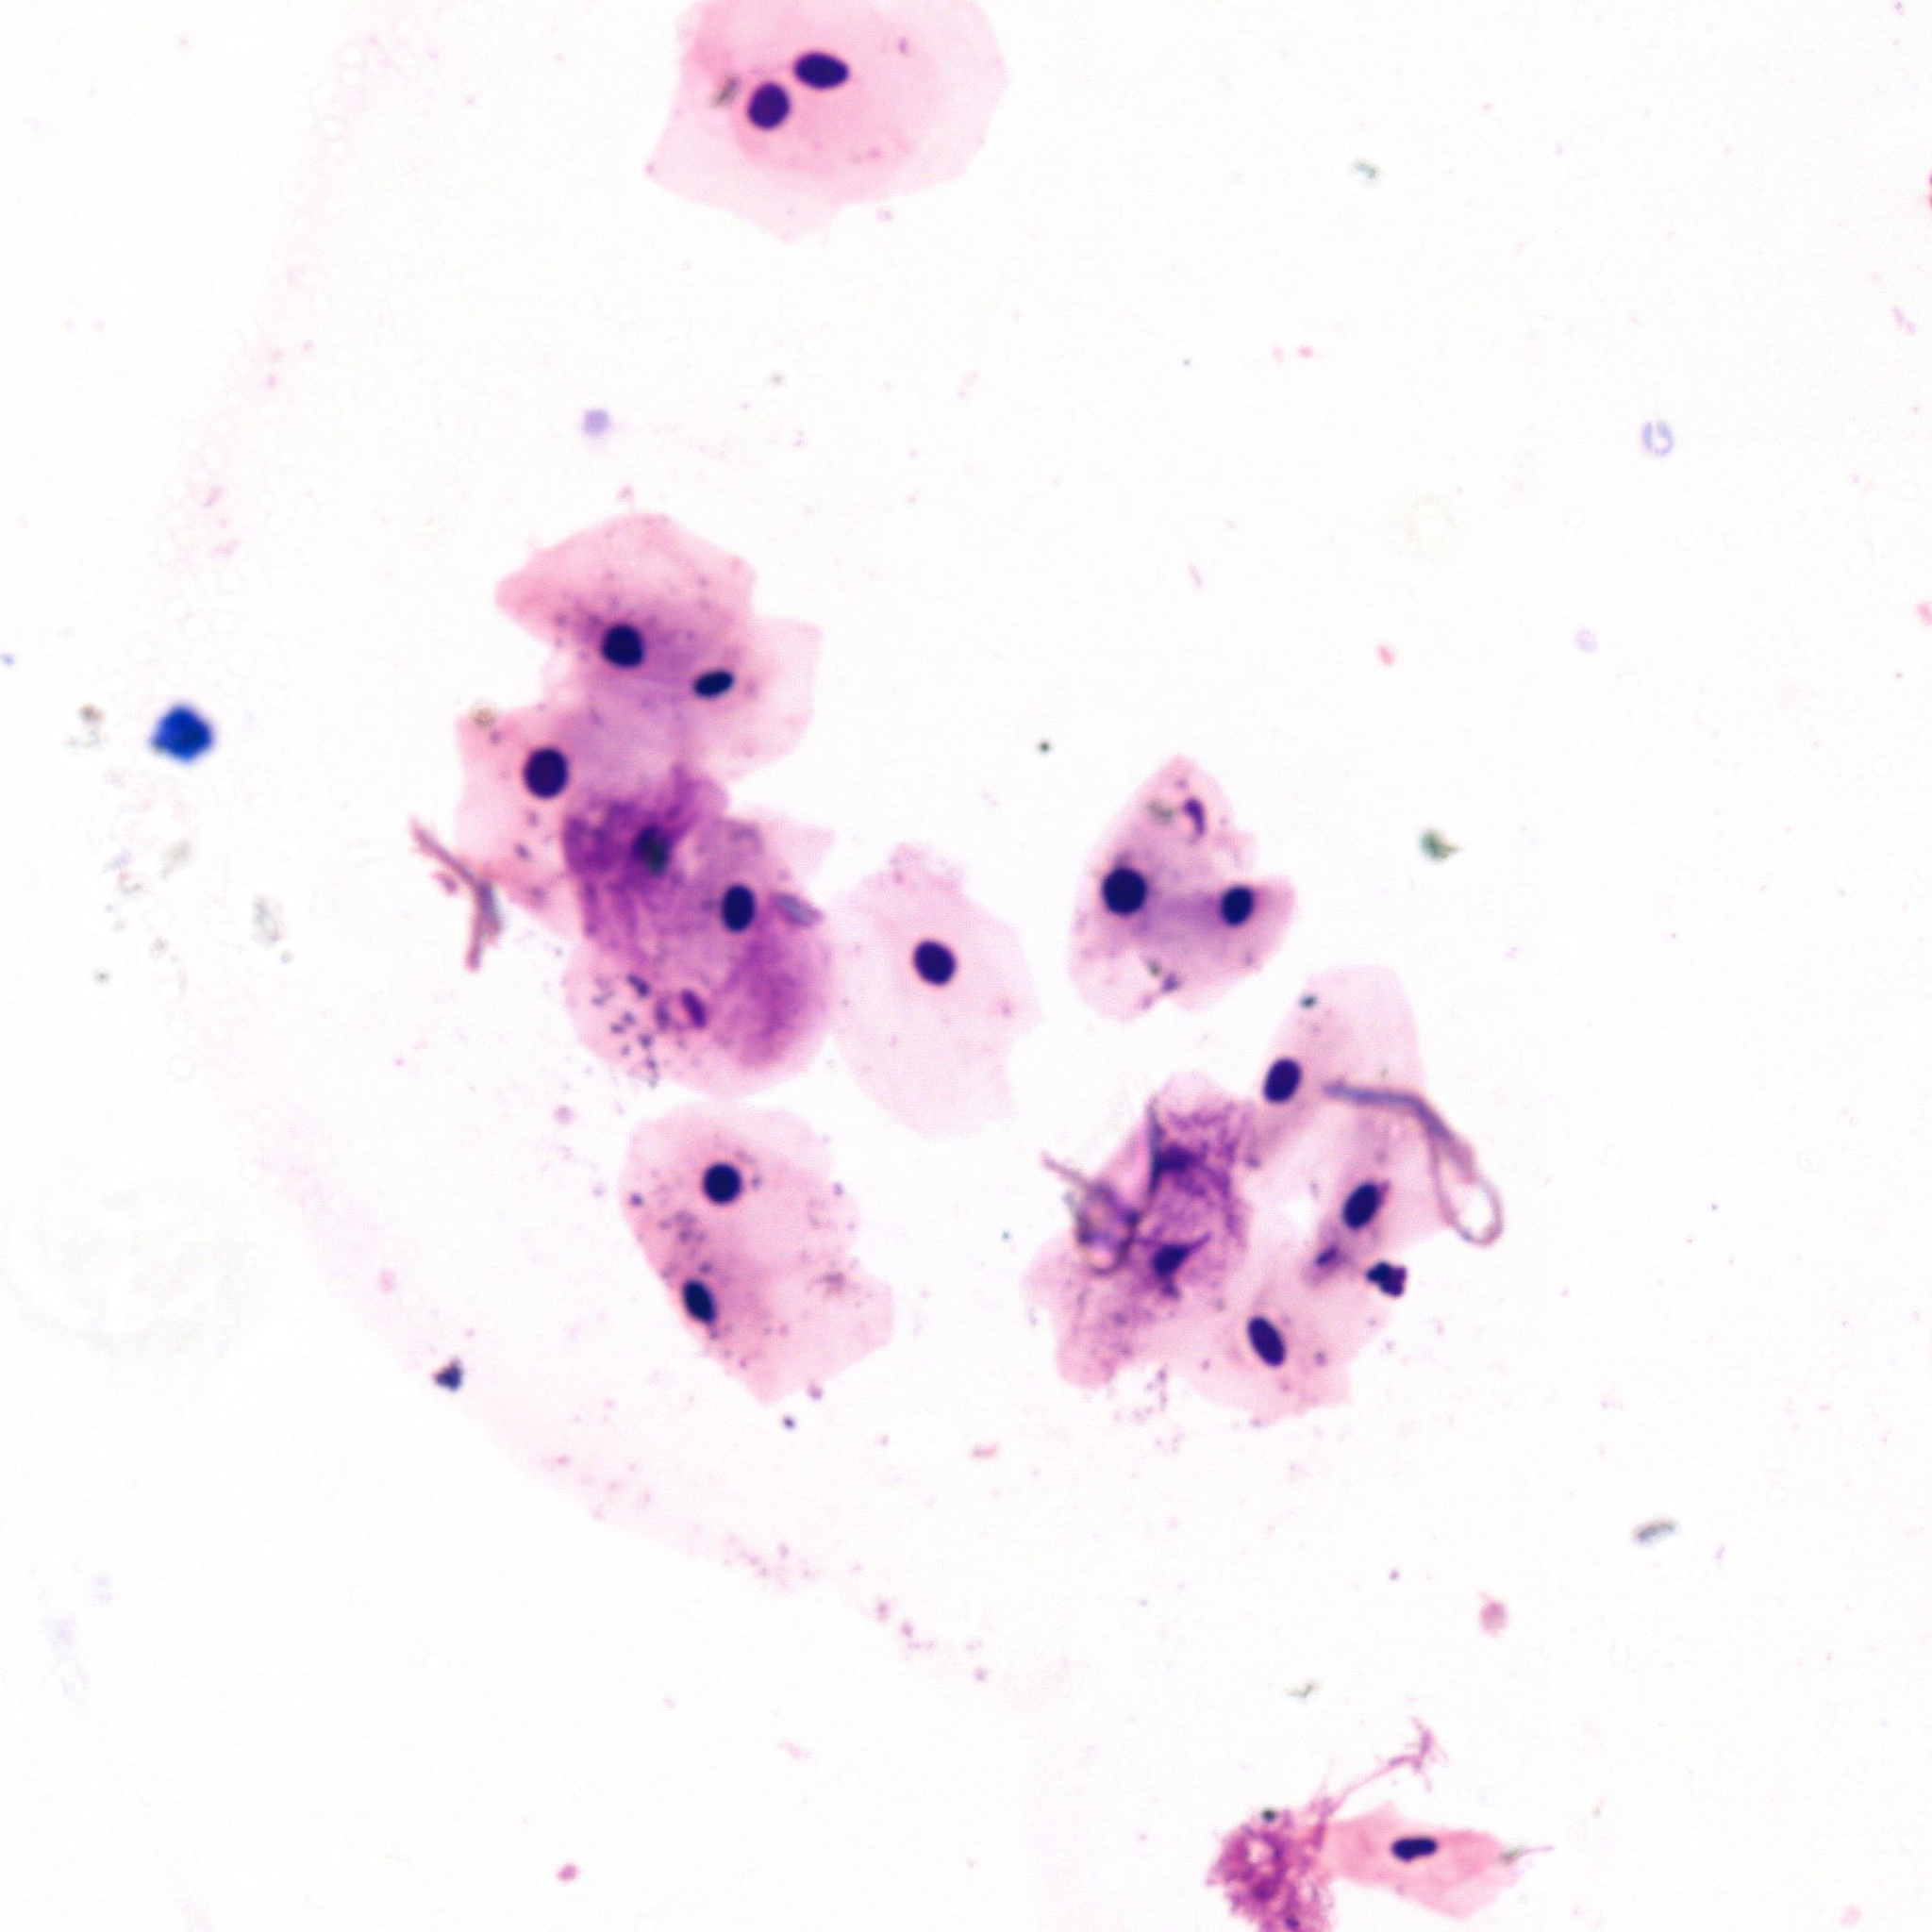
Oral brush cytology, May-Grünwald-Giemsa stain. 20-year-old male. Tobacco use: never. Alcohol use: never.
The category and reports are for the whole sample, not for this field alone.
Sample category I (scale I to IV): normal or benign squamous epithelial cells, no cytological atypia.
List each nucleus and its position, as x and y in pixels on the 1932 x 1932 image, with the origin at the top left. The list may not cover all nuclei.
Nuclei: x=821, y=71; x=768, y=108; x=623, y=646; x=715, y=684; x=545, y=774; x=1126, y=891; x=1238, y=906; x=739, y=910; x=934, y=962; x=1282, y=1082; x=724, y=1183; x=1362, y=1205; x=1266, y=1342
Original report on the patient: Normal.
Later read of this slide: Normal.